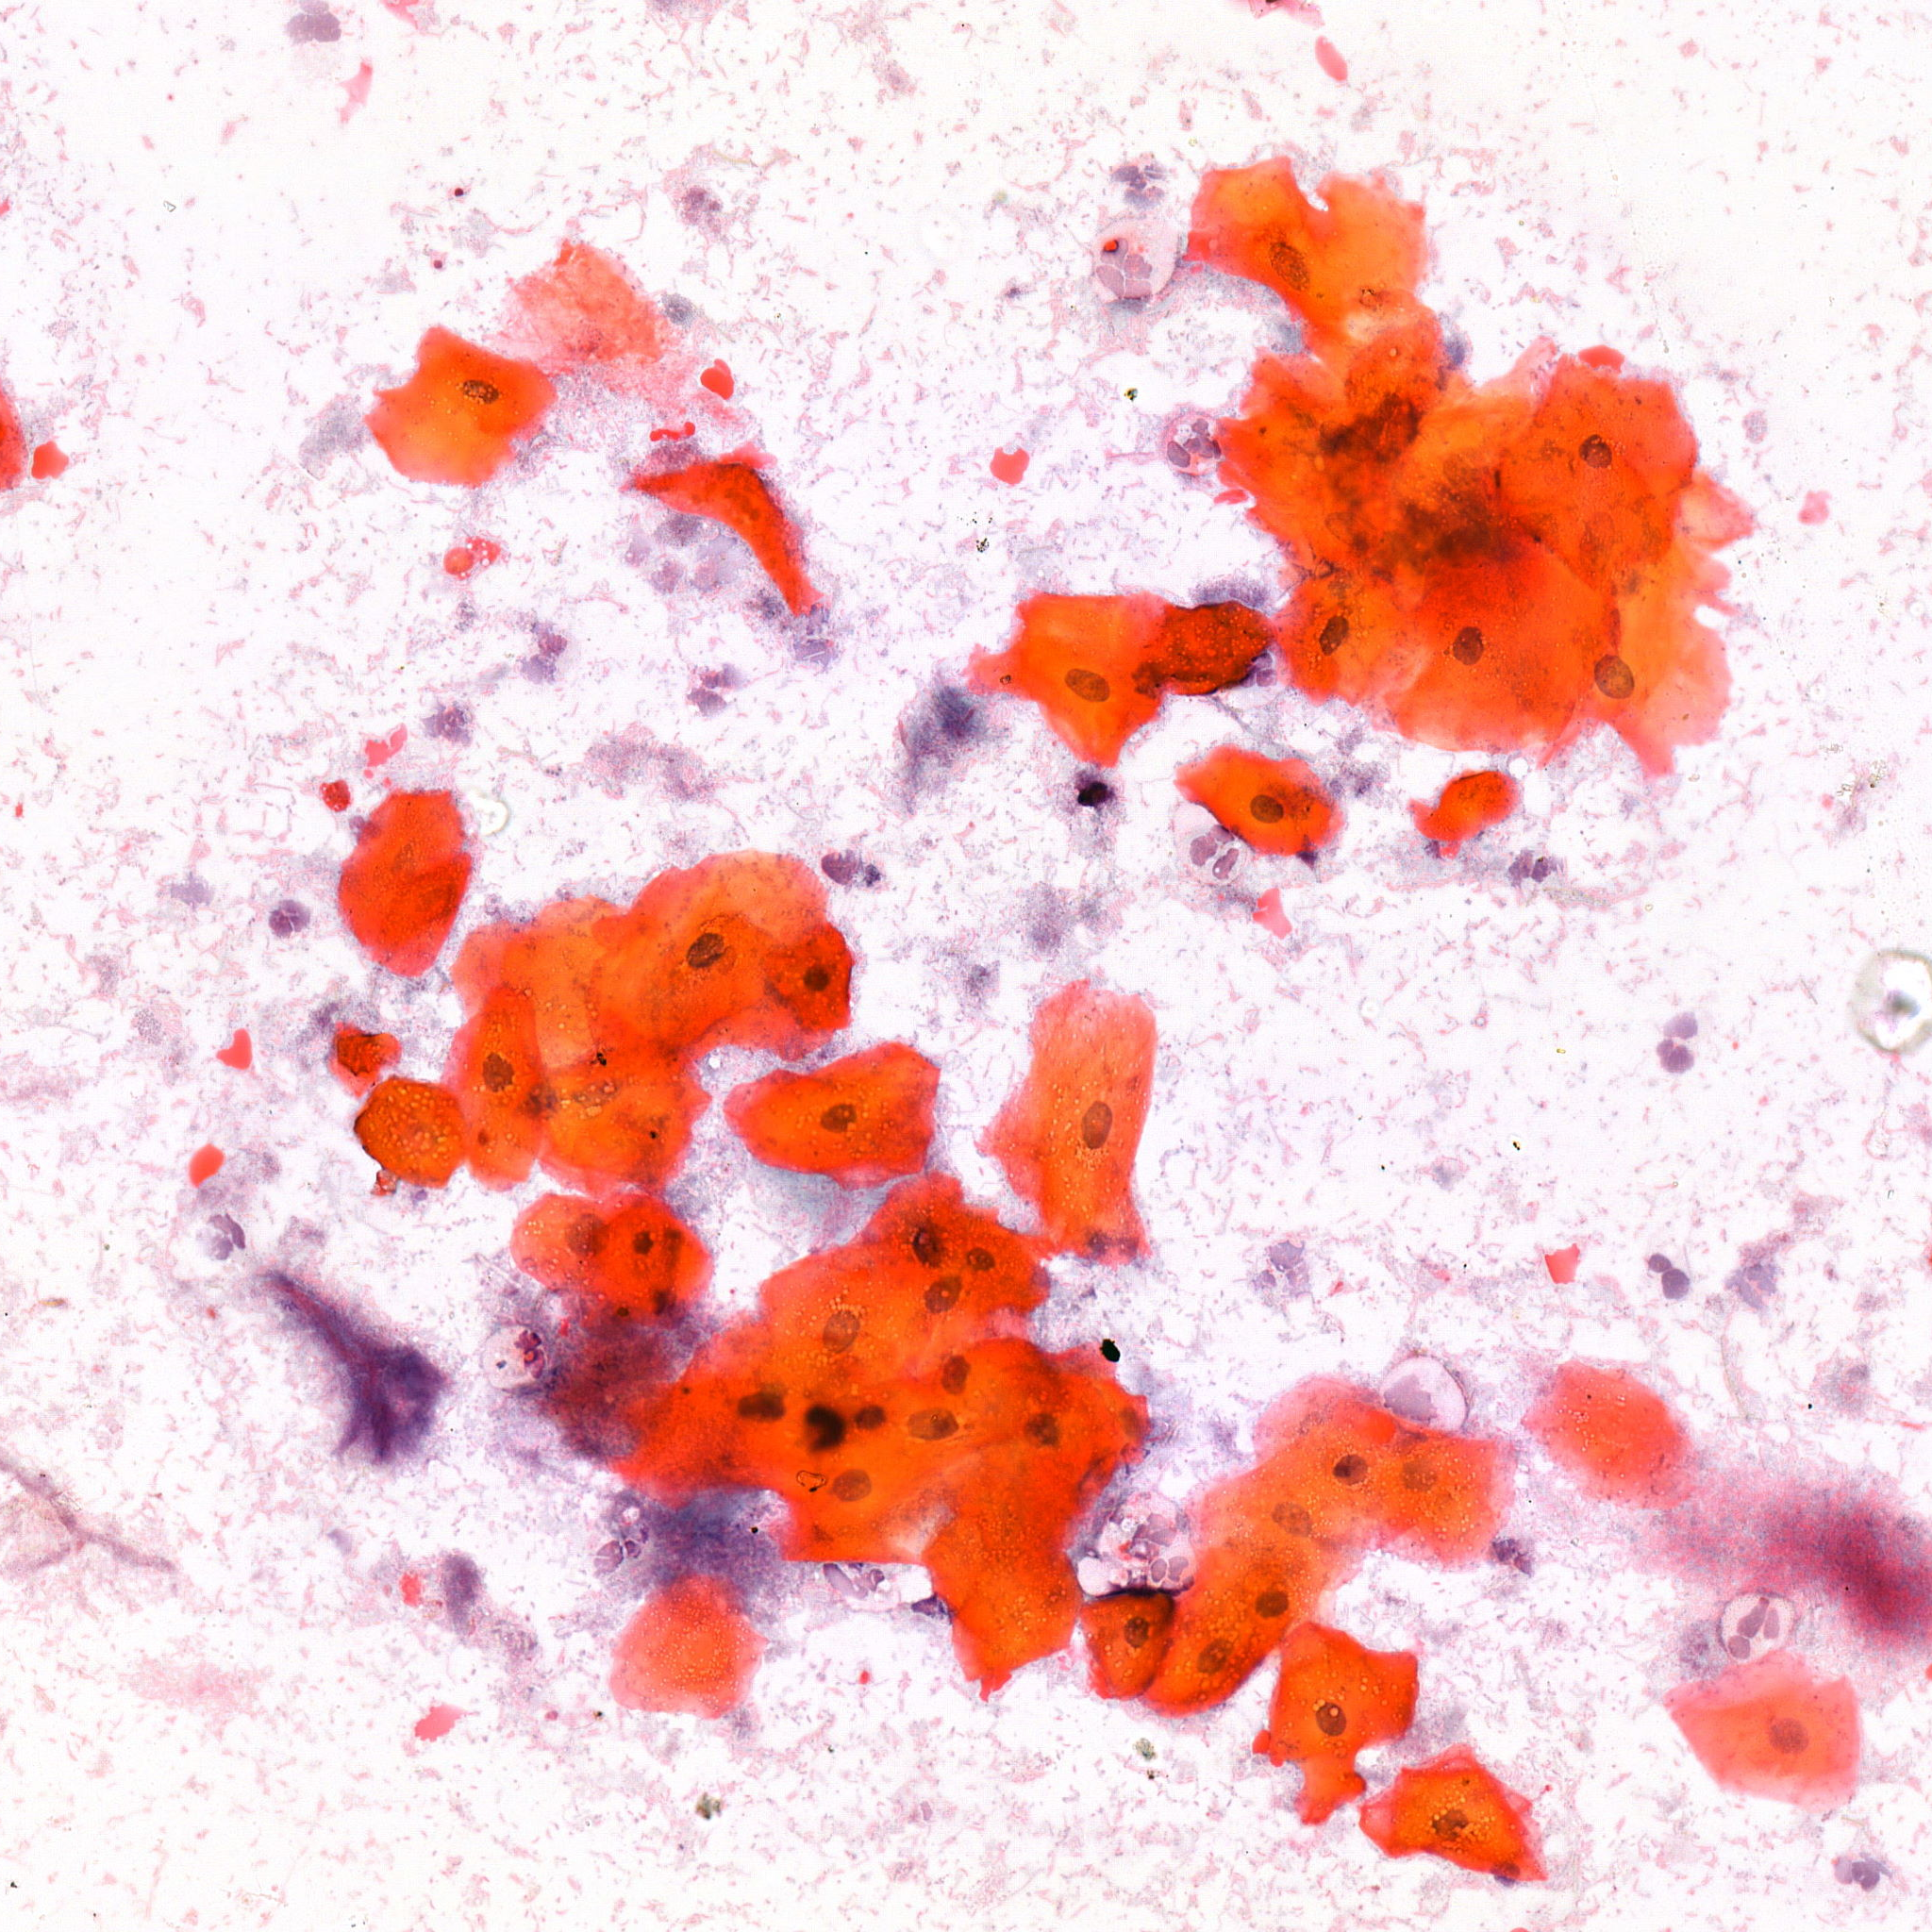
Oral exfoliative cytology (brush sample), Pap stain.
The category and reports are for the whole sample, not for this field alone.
The sample was graded category I on a scale from I to IV: benign squamous cells without atypia.
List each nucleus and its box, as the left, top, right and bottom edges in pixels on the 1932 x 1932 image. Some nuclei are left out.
Nuclei: left=1267, top=241, right=1310, bottom=291; left=459, top=380, right=498, bottom=404; left=1578, top=434, right=1611, bottom=468; left=1320, top=615, right=1348, bottom=656; left=1453, top=627, right=1485, bottom=664; left=1595, top=658, right=1634, bottom=700; left=1064, top=670, right=1109, bottom=702; left=1249, top=794, right=1284, bottom=824; left=687, top=933, right=723, bottom=968; left=803, top=965, right=830, bottom=992; left=480, top=1056, right=512, bottom=1090; left=818, top=1102, right=857, bottom=1132; left=1083, top=1099, right=1112, bottom=1148; left=562, top=1211, right=608, bottom=1257; left=911, top=1222, right=945, bottom=1268; left=924, top=1275, right=962, bottom=1315; left=823, top=1310, right=859, bottom=1356; left=941, top=1354, right=972, bottom=1394; left=858, top=1406, right=886, bottom=1427; left=908, top=1409, right=958, bottom=1441; left=1025, top=1414, right=1057, bottom=1446; left=1332, top=1457, right=1368, bottom=1485; left=1403, top=1460, right=1436, bottom=1491; left=833, top=1469, right=873, bottom=1503; left=1270, top=1504, right=1312, bottom=1537; left=1255, top=1591, right=1289, bottom=1621; left=1124, top=1619, right=1149, bottom=1647; left=1198, top=1638, right=1238, bottom=1674; left=1313, top=1702, right=1347, bottom=1737; left=1769, top=1718, right=1808, bottom=1752; left=1431, top=1809, right=1468, bottom=1840
Patient's initial cytology report: Focal dense lymphocytic infiltrate with fibrosis.
Review of this slide: Normal, uneven smear.